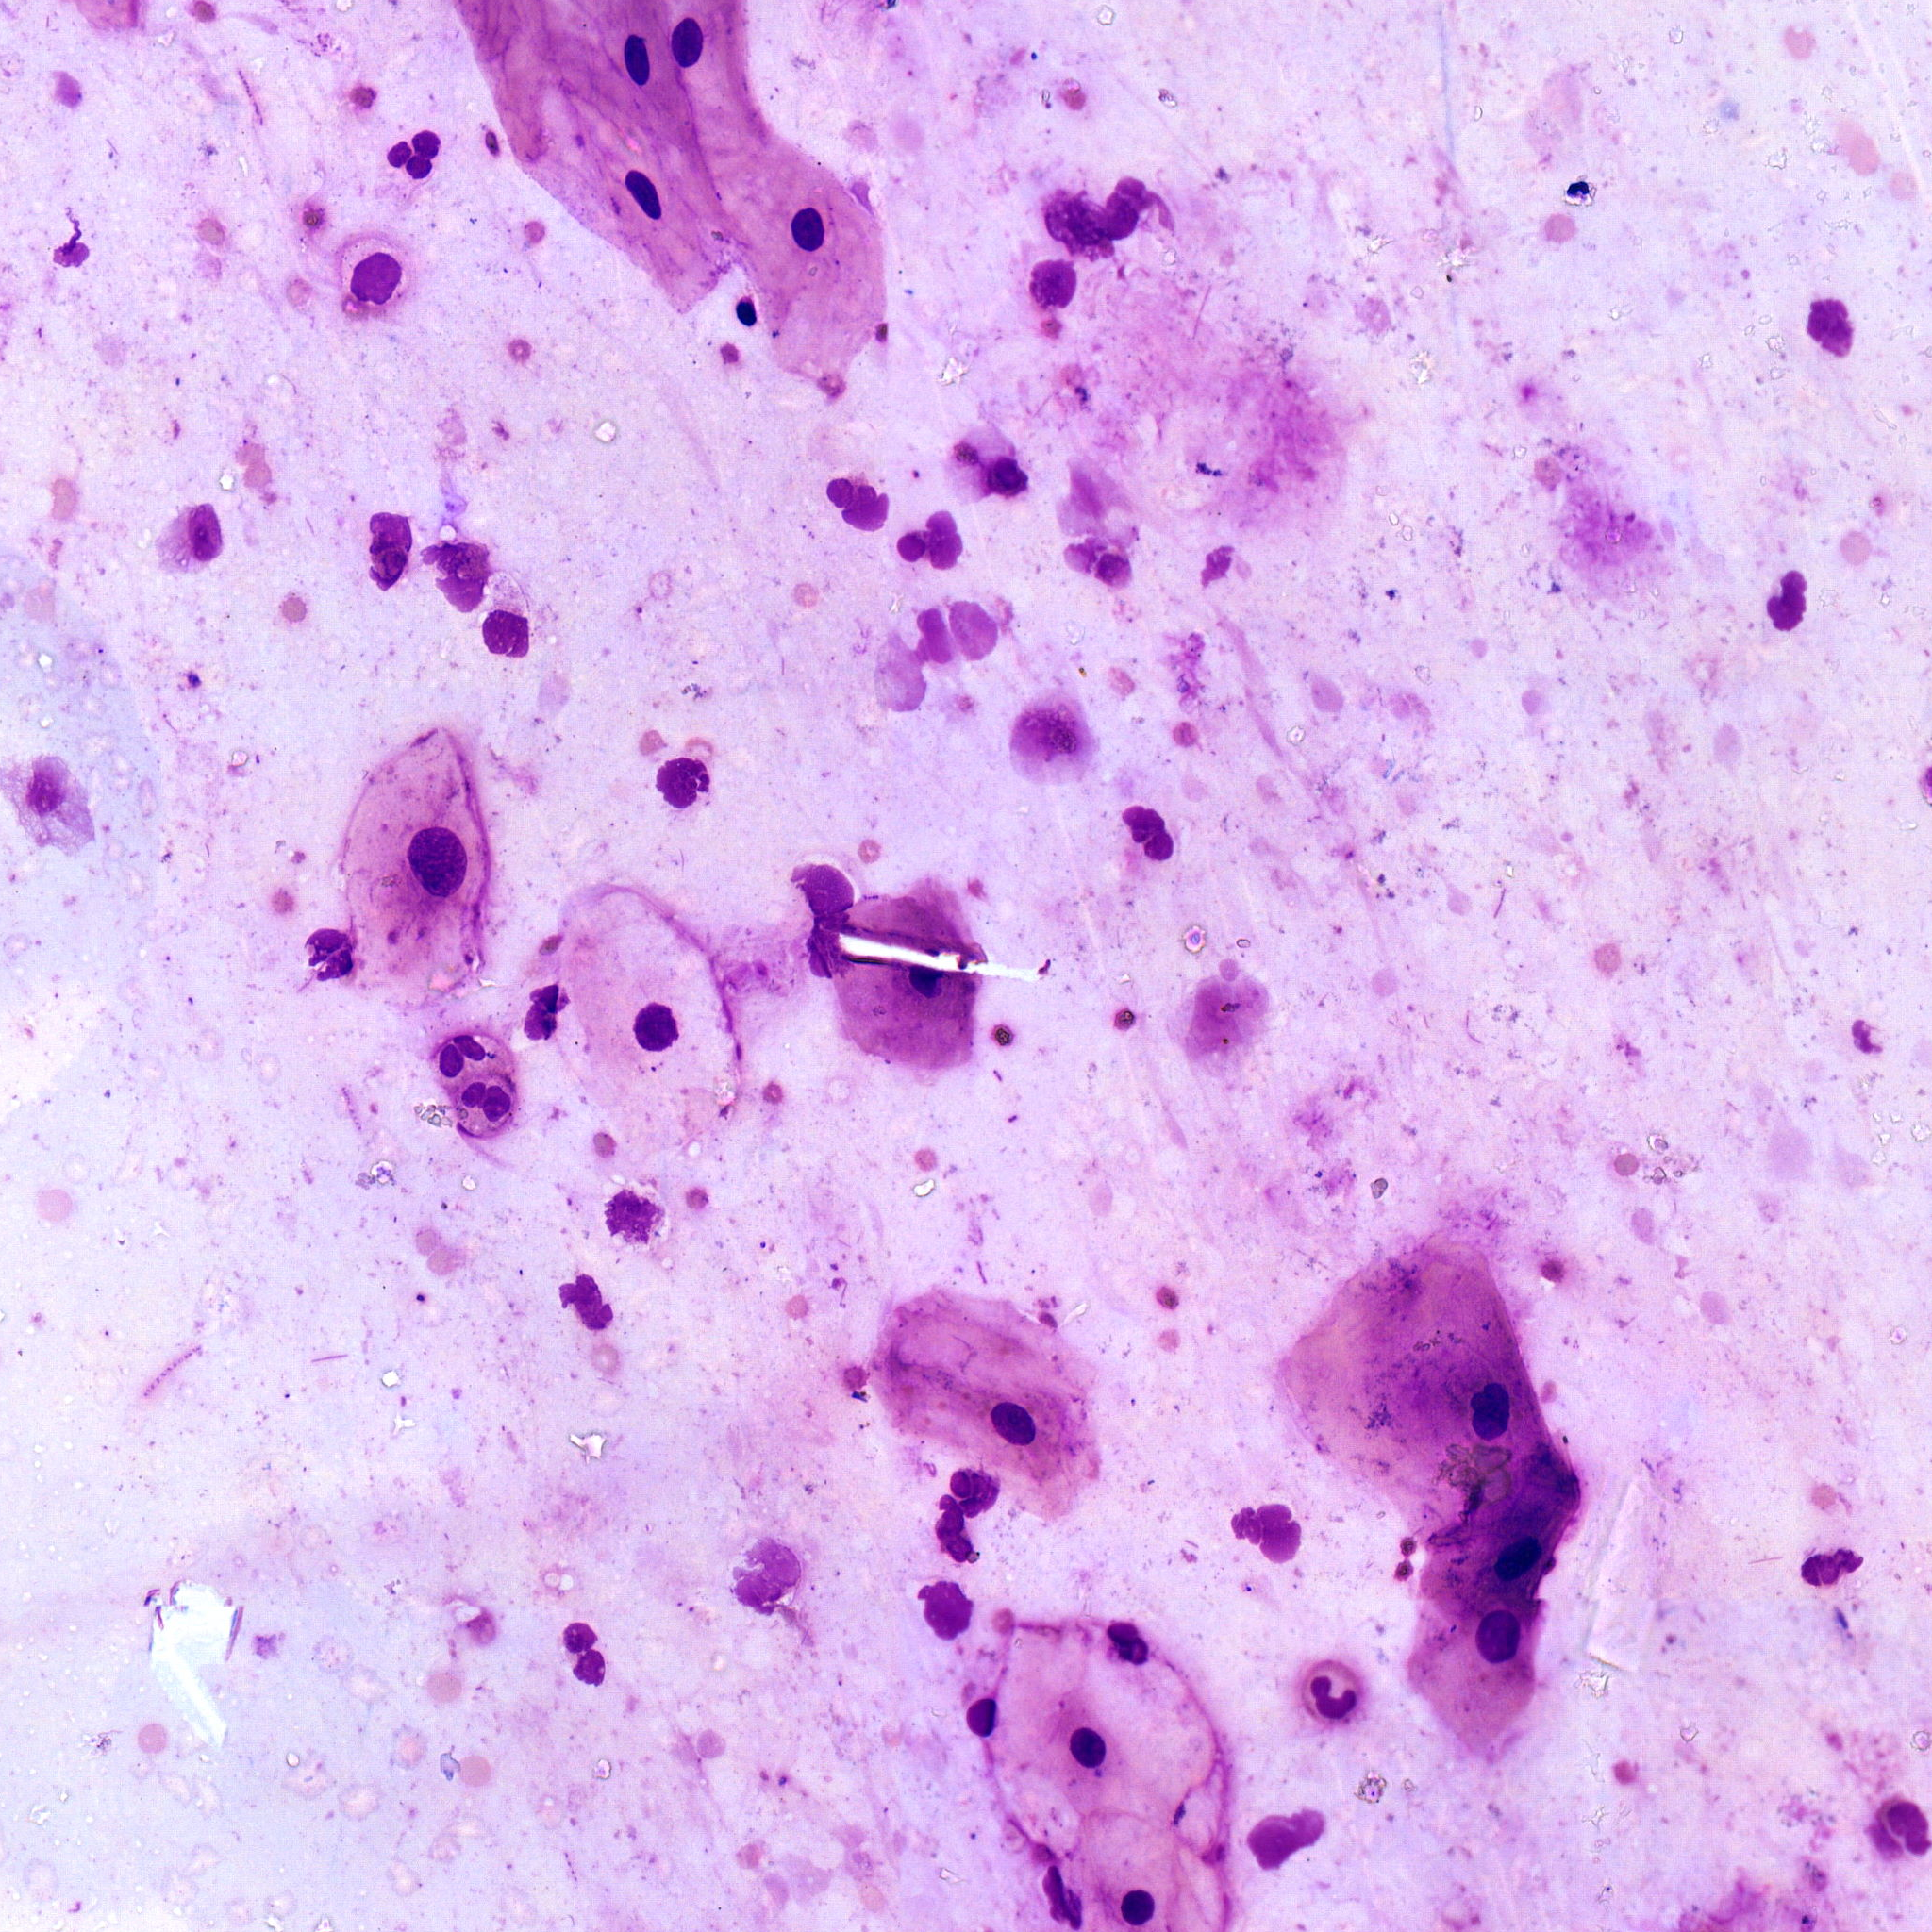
Oral exfoliative cytology (brush sample), May-Grünwald-Giemsa stain.
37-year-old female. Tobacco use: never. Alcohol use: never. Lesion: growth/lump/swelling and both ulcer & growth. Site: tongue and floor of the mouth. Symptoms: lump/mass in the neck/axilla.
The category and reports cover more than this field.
The sample was graded category I on a scale from I to IV: normal or benign squamous epithelial cells, no cytological atypia.
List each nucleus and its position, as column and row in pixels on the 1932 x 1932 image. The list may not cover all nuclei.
Nuclei: column 687, row 42; column 636, row 59; column 642, row 194; column 807, row 229; column 436, row 862; column 924, row 982; column 656, row 1026; column 1491, row 1412; column 1012, row 1423; column 1518, row 1558; column 1497, row 1636; column 983, row 1718; column 1087, row 1748; column 1137, row 1907
Patient's initial cytology report: Normal.
Review of this slide: NILM.